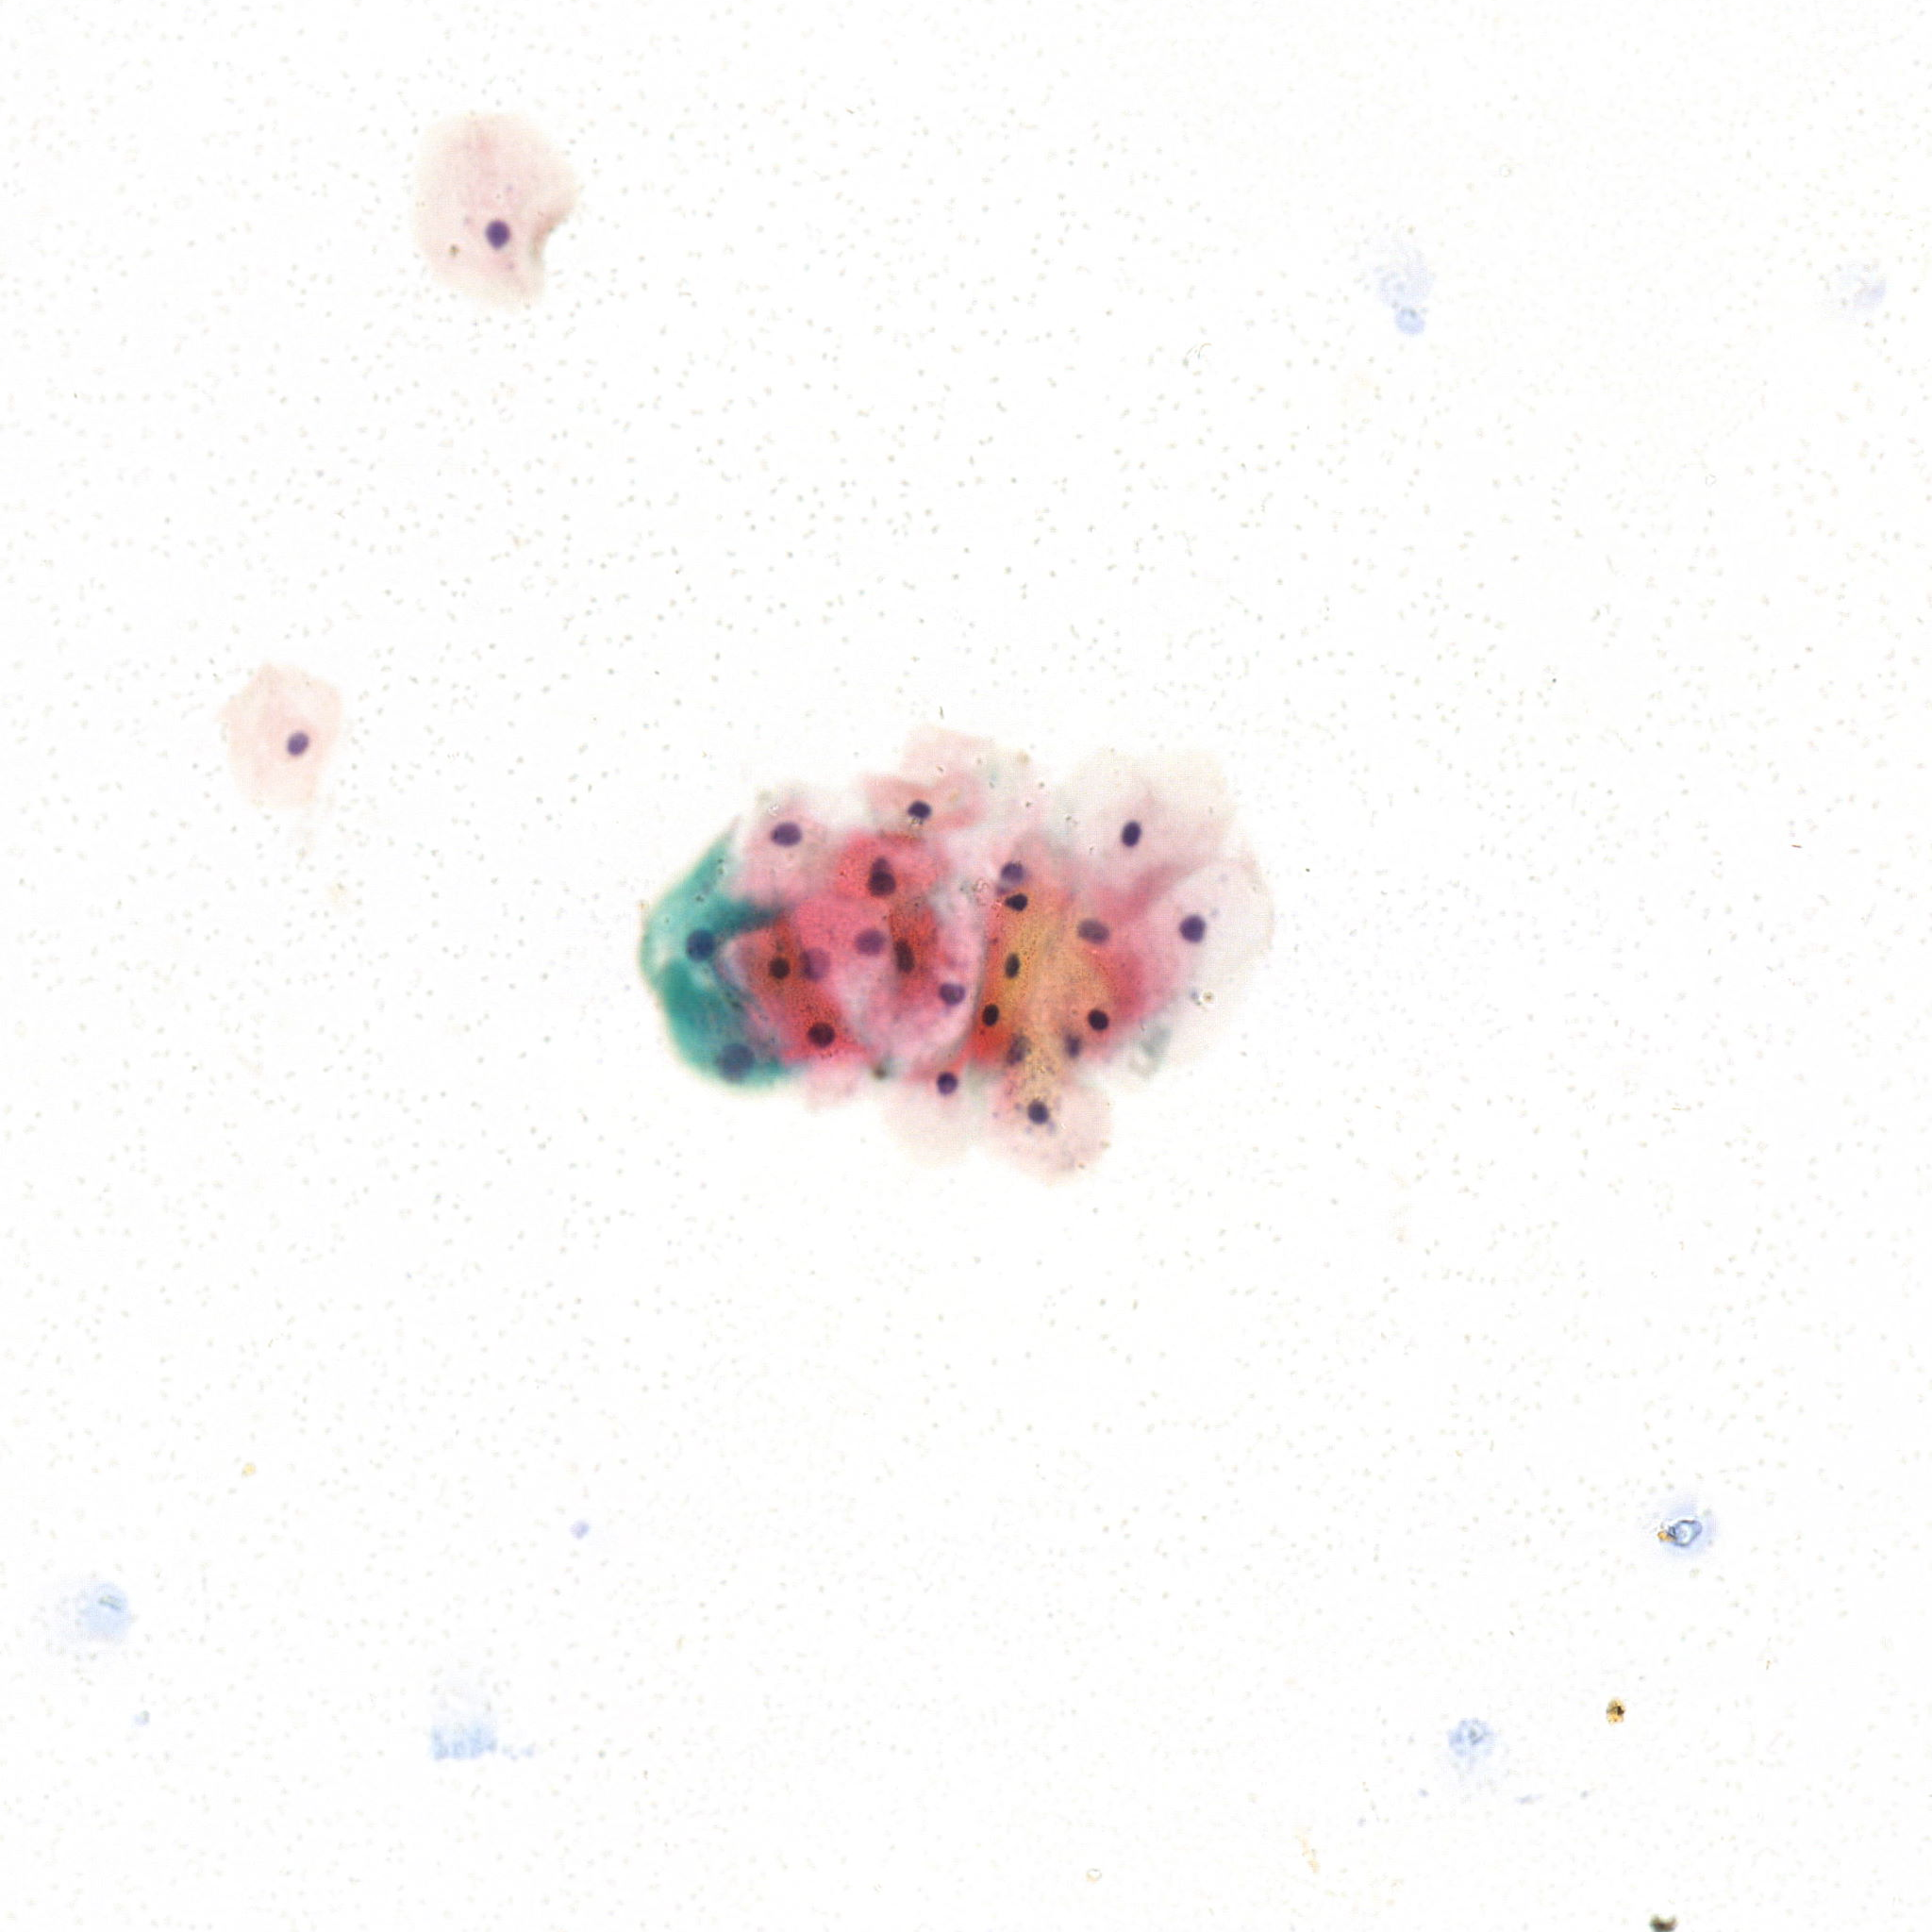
Oral brush cytology, Pap stain.
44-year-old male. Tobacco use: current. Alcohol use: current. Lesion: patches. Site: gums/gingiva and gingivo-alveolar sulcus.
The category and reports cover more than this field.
Sample category I (scale I to IV): benign squamous cells without atypia.
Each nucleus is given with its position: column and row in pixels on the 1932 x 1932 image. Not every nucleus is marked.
Nuclei: column 498, row 233; column 299, row 745; column 917, row 809; column 1131, row 834; column 786, row 835; column 1015, row 874; column 883, row 877; column 1015, row 902; column 1191, row 929; column 1093, row 932; column 870, row 943; column 701, row 946; column 903, row 956; column 815, row 963; column 1013, row 966; column 952, row 995; column 990, row 1015; column 1098, row 1021; column 821, row 1036; column 1072, row 1046; column 1019, row 1050; column 735, row 1063; column 947, row 1083; column 1038, row 1111
Original report on the patient: Absence of atypical or abnormal cells.
Later read of this slide: Normal.